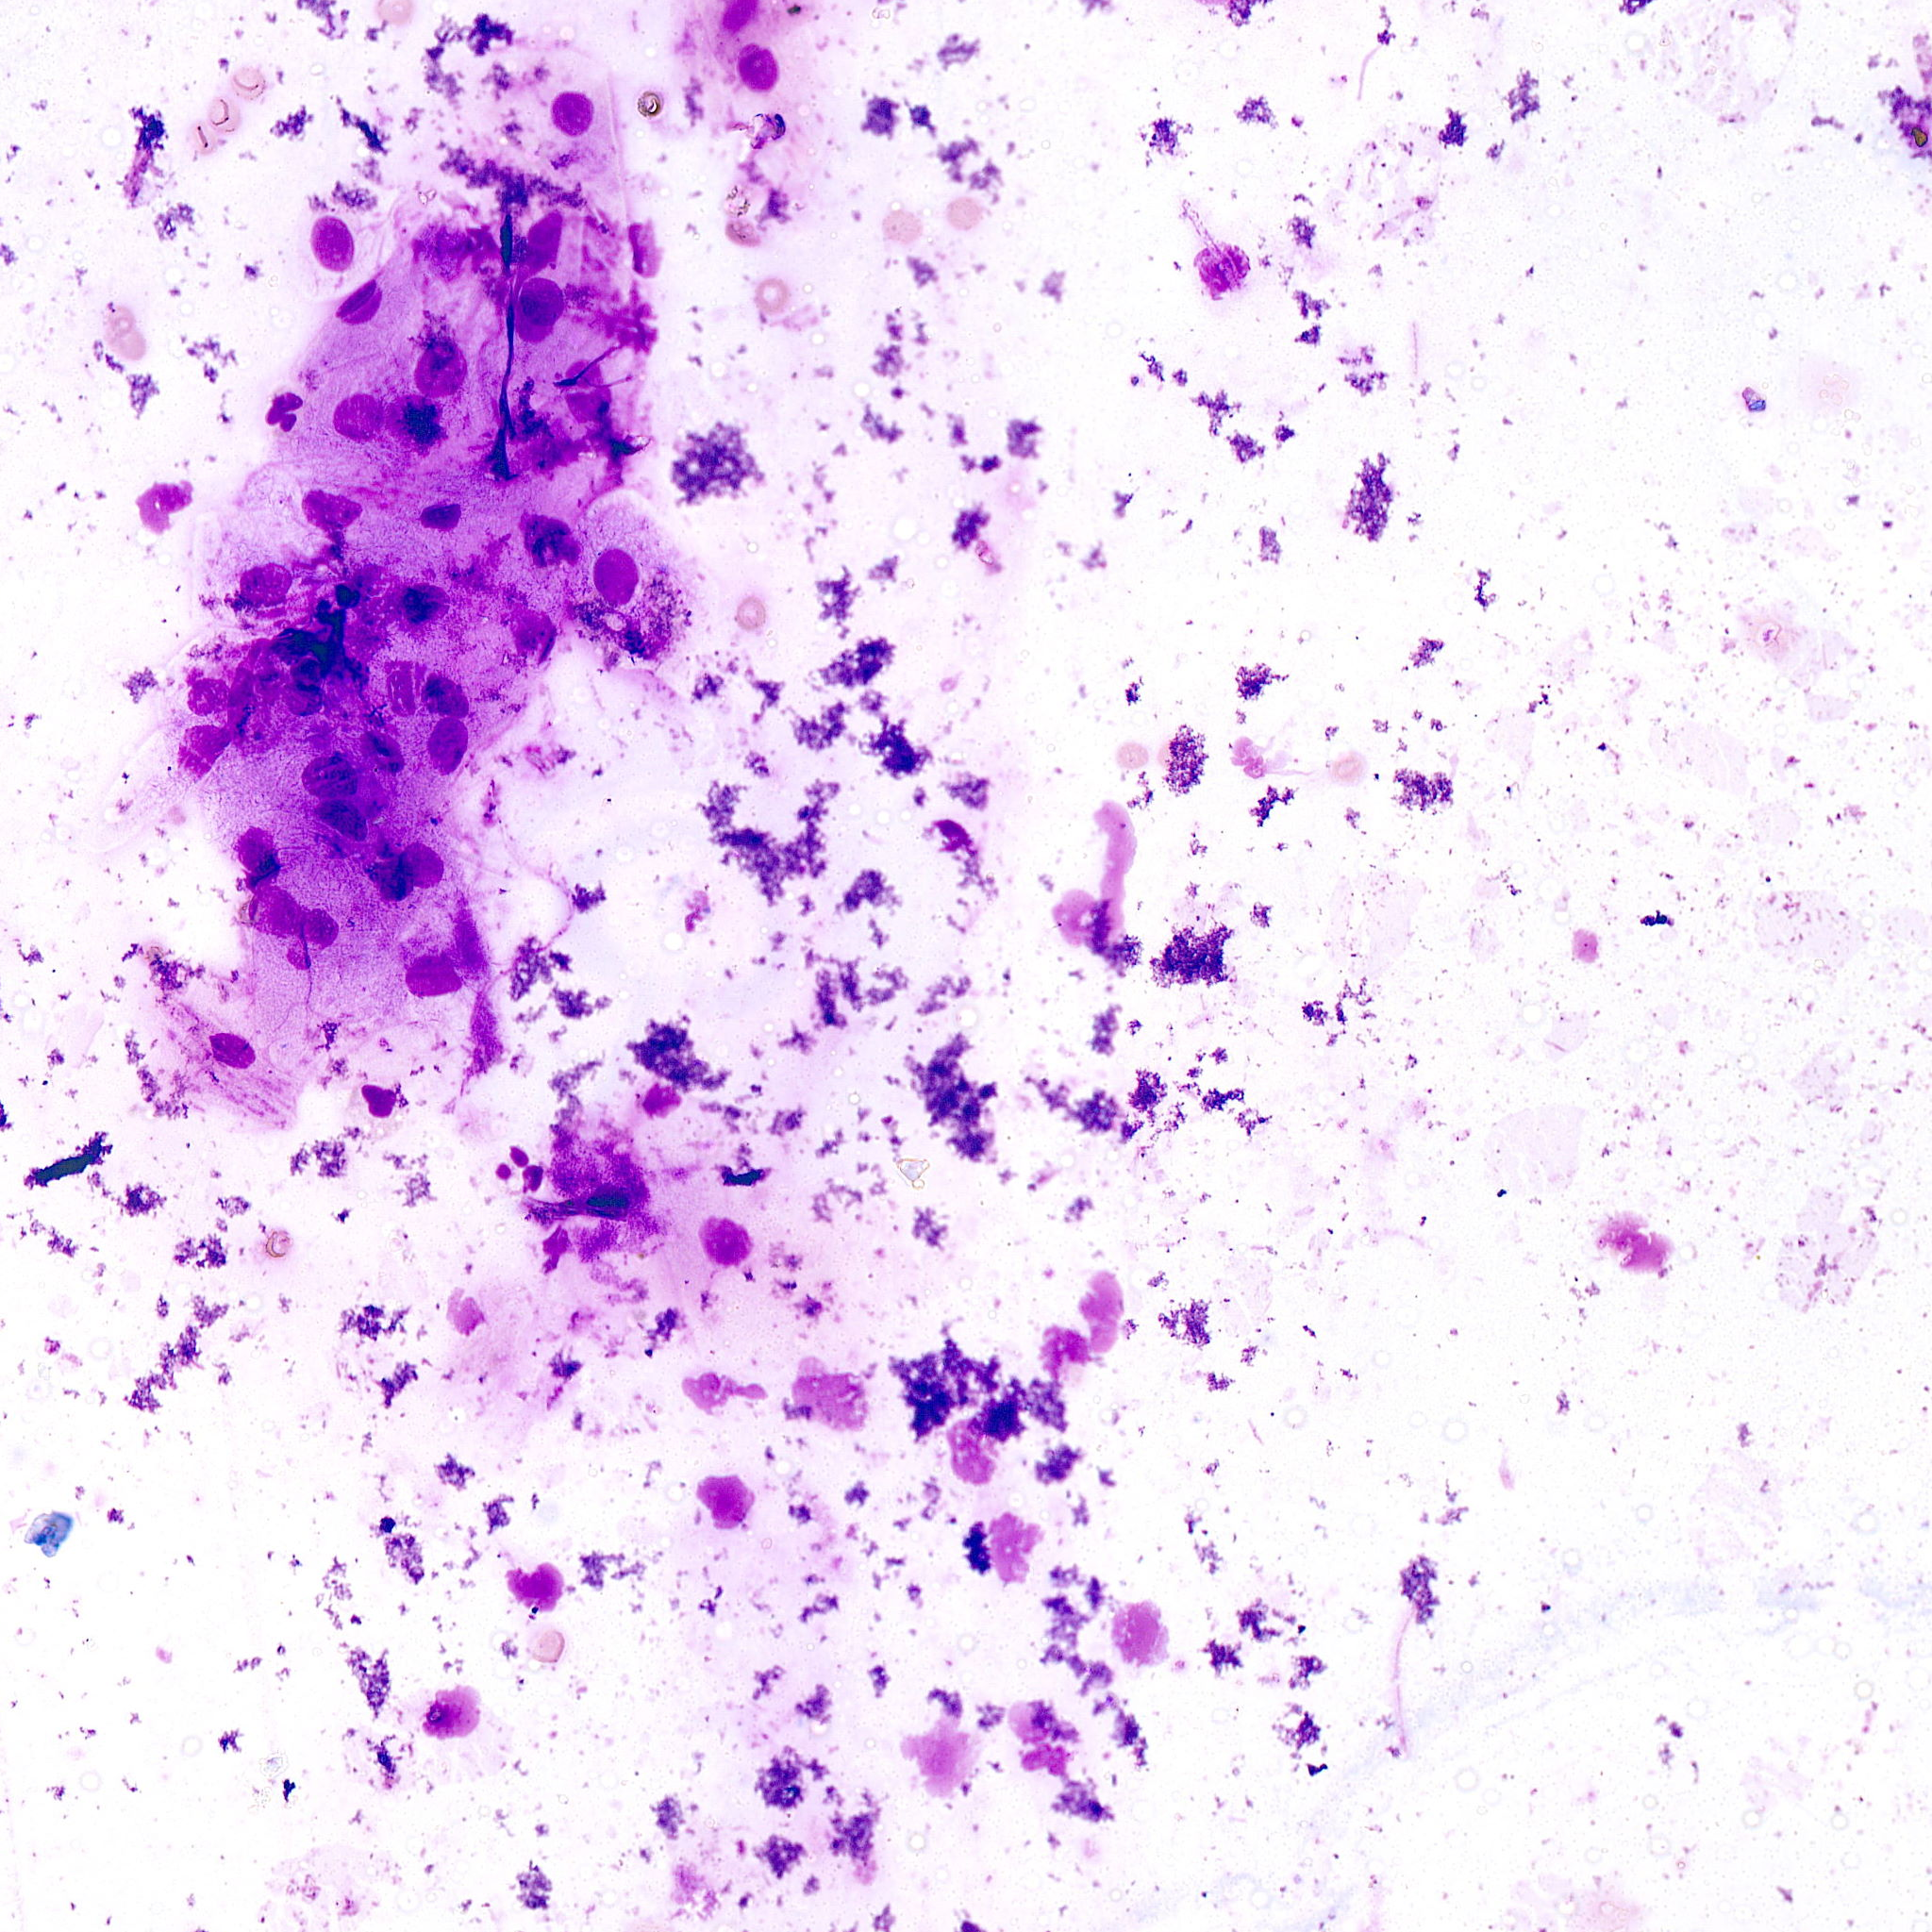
Cells brushed from the oral mucosa, May-Grünwald-Giemsa stain.
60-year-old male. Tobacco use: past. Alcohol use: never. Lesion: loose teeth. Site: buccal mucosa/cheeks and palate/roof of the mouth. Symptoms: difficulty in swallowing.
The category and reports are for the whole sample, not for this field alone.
The sample was graded category IV on a scale from I to IV: malignant cells.
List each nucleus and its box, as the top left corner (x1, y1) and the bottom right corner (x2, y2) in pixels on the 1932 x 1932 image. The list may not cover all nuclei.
Nuclei: x1=738, y1=44, x2=777, y2=92; x1=551, y1=92, x2=593, y2=136; x1=521, y1=278, x2=563, y2=324; x1=417, y1=338, x2=465, y2=397; x1=333, y1=393, x2=385, y2=441; x1=389, y1=394, x2=443, y2=451; x1=302, y1=491, x2=360, y2=530; x1=592, y1=548, x2=639, y2=608; x1=241, y1=564, x2=291, y2=605; x1=428, y1=718, x2=467, y2=774; x1=304, y1=756, x2=358, y2=797; x1=402, y1=843, x2=442, y2=887; x1=249, y1=883, x2=301, y2=938; x1=405, y1=960, x2=462, y2=996; x1=208, y1=1032, x2=255, y2=1068; x1=700, y1=1217, x2=751, y2=1266
First report, for the patient: Squamous cell carcinoma with chronic ulceration and acute chronic inflammation.
Second report, for this slide: Malignant cells, high N/C ratio; SCC.